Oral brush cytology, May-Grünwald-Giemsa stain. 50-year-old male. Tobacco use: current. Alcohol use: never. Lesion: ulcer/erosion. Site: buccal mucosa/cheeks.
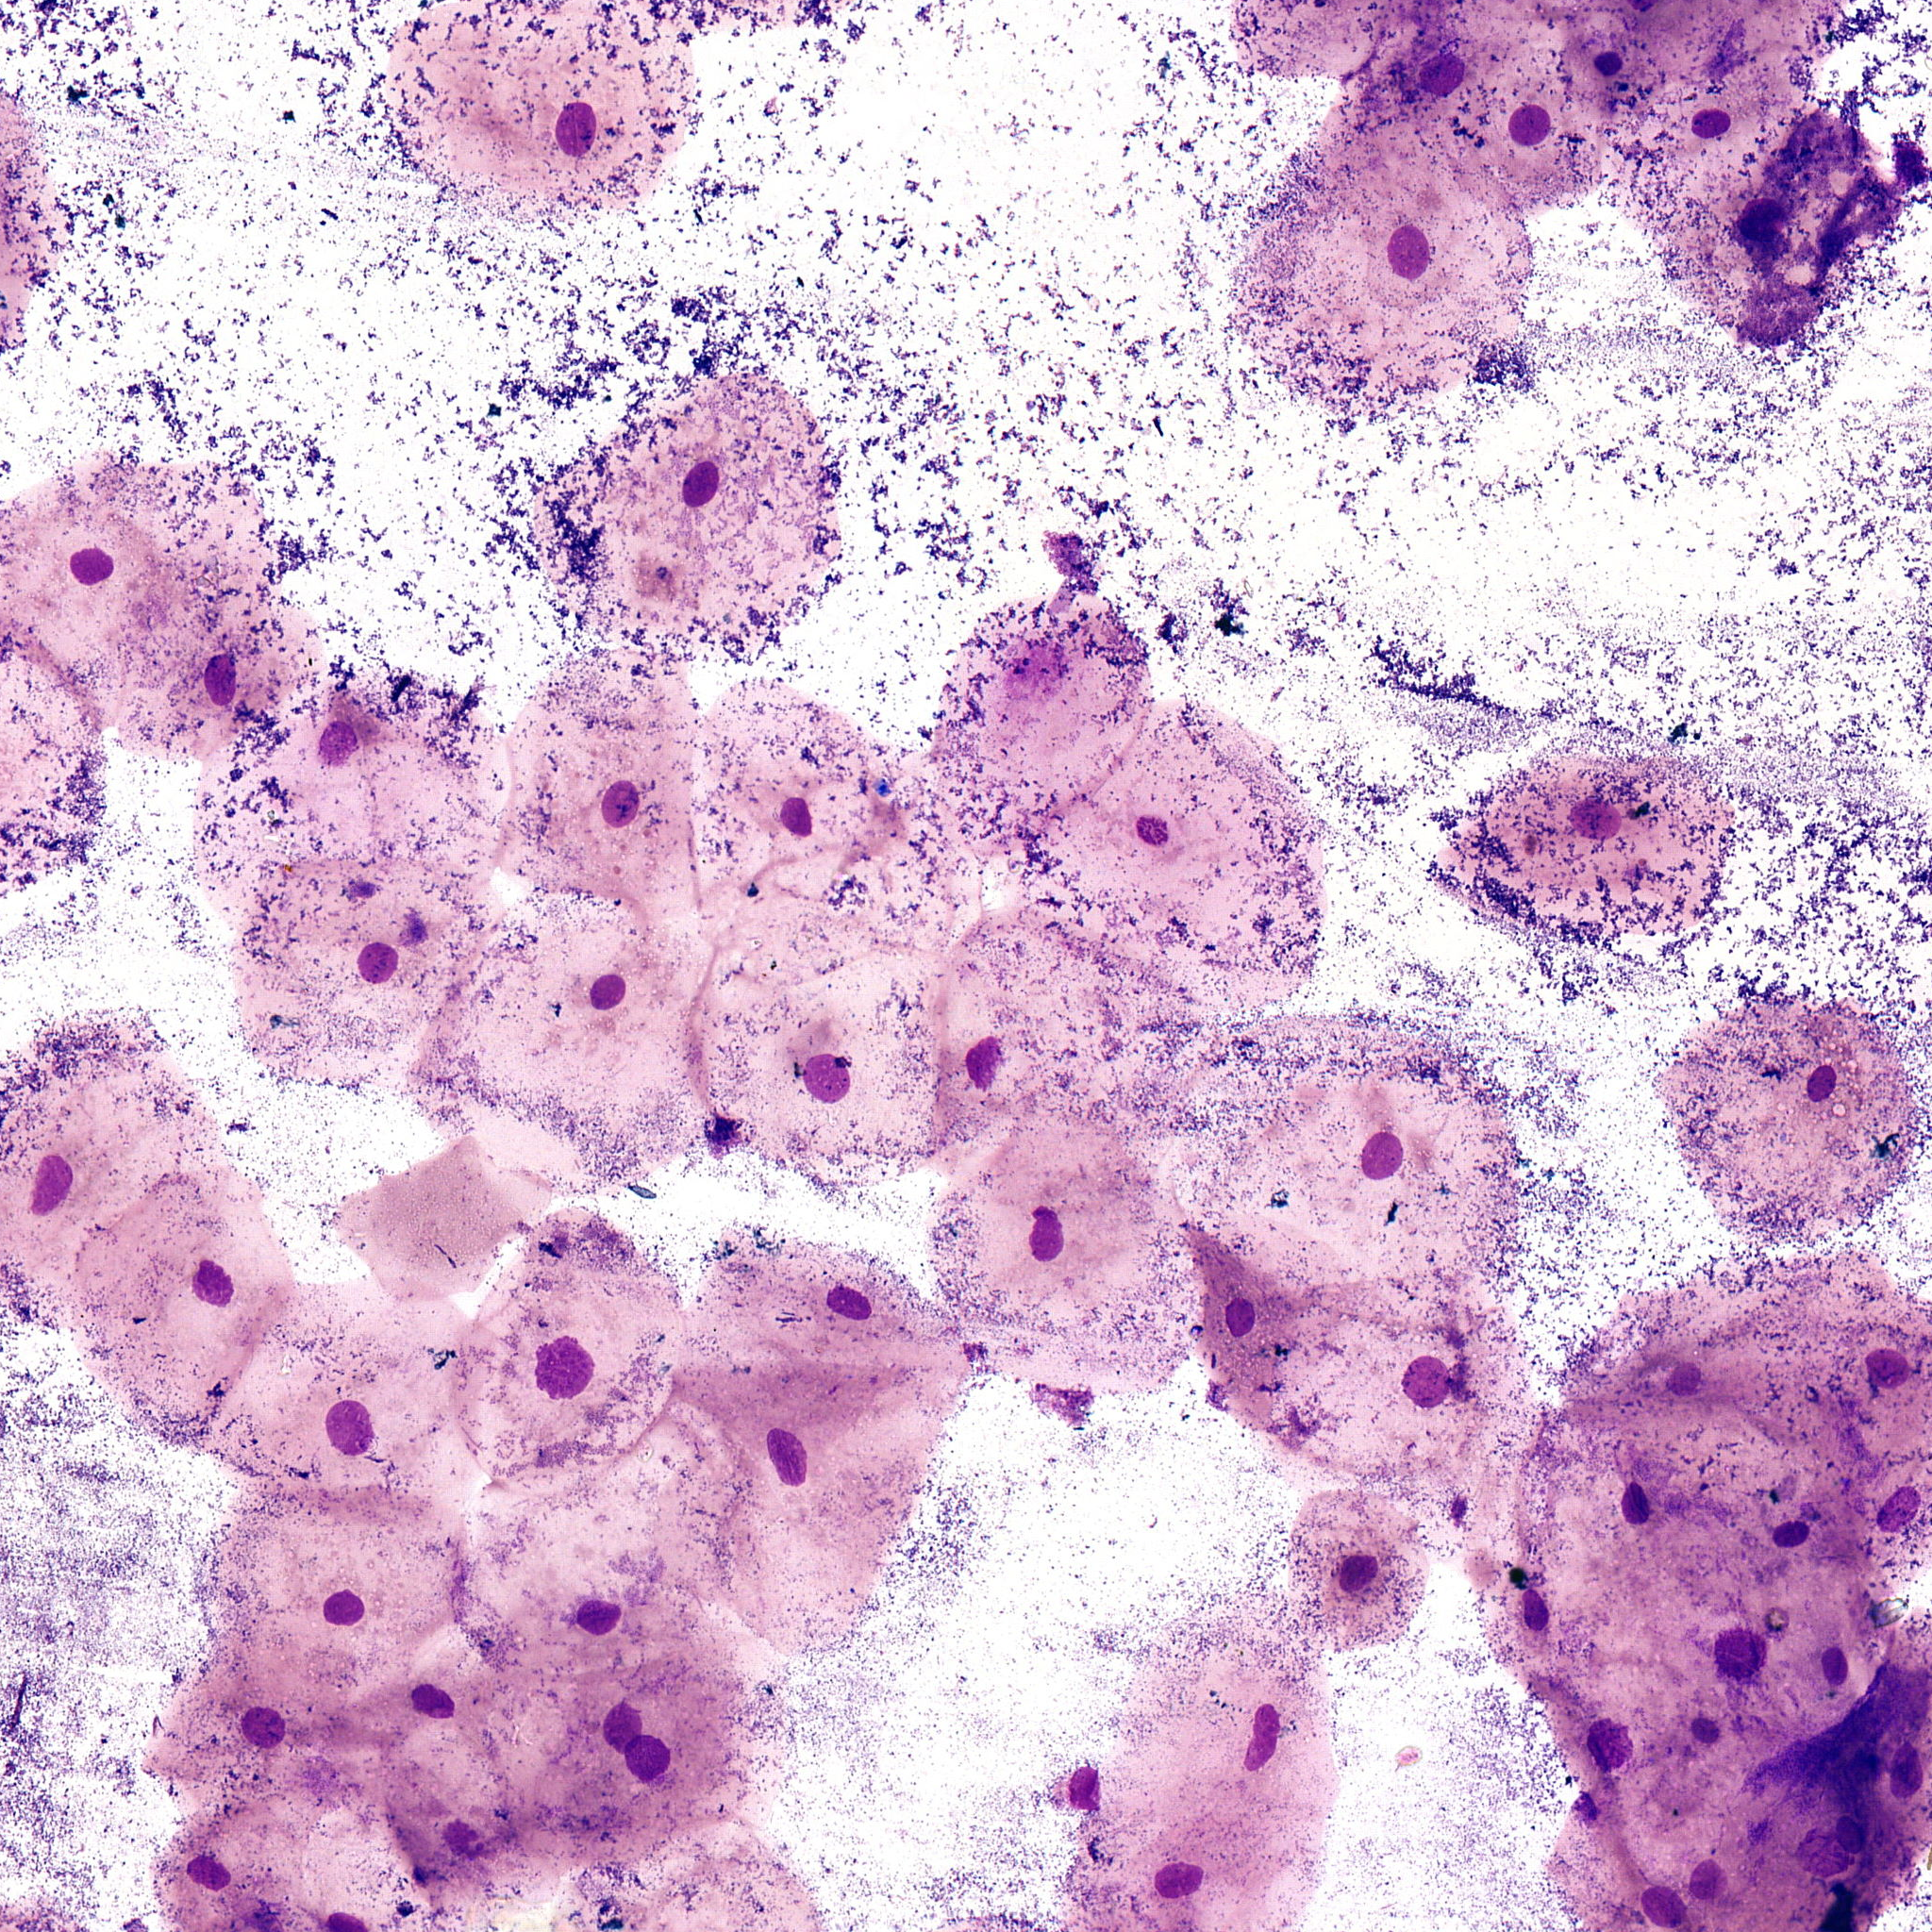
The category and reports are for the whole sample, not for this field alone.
Cytological category of the sample: I of IV, normal or benign squamous epithelial cells, no cytological atypia.
Original report on the patient: Normal.
Later read of this slide: NILM.
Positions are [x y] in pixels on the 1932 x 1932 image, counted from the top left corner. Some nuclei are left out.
Nuclei: [1441 75]; [1711 124]; [1530 125]; [575 130]; [1760 220]; [1408 252]; [701 483]; [92 567]; [219 680]; [338 743]; [621 805]; [797 817]; [1595 818]; [1152 831]; [377 963]; [607 991]; [983 1062]; [827 1078]; [1823 1083]; [1381 1156]; [53 1184]; [1047 1234]; [213 1283]; [848 1303]; [1239 1317]; [565 1367]; [1888 1368]; [1683 1379]; [1425 1382]; [350 1427]; [786 1457]; [1635 1504]; [1899 1509]; [1790 1535]; [1358 1573]; [344 1607]; [1535 1611]; [598 1616]; [1741 1653]; [1836 1666]; [433 1701]; [262 1727]; [623 1728]; [1706 1730]; [1261 1738]; [1610 1744]; [647 1758]; [1907 1772]; [208 1874]; [1708 1879]; [1179 1879]; [1663 1907]